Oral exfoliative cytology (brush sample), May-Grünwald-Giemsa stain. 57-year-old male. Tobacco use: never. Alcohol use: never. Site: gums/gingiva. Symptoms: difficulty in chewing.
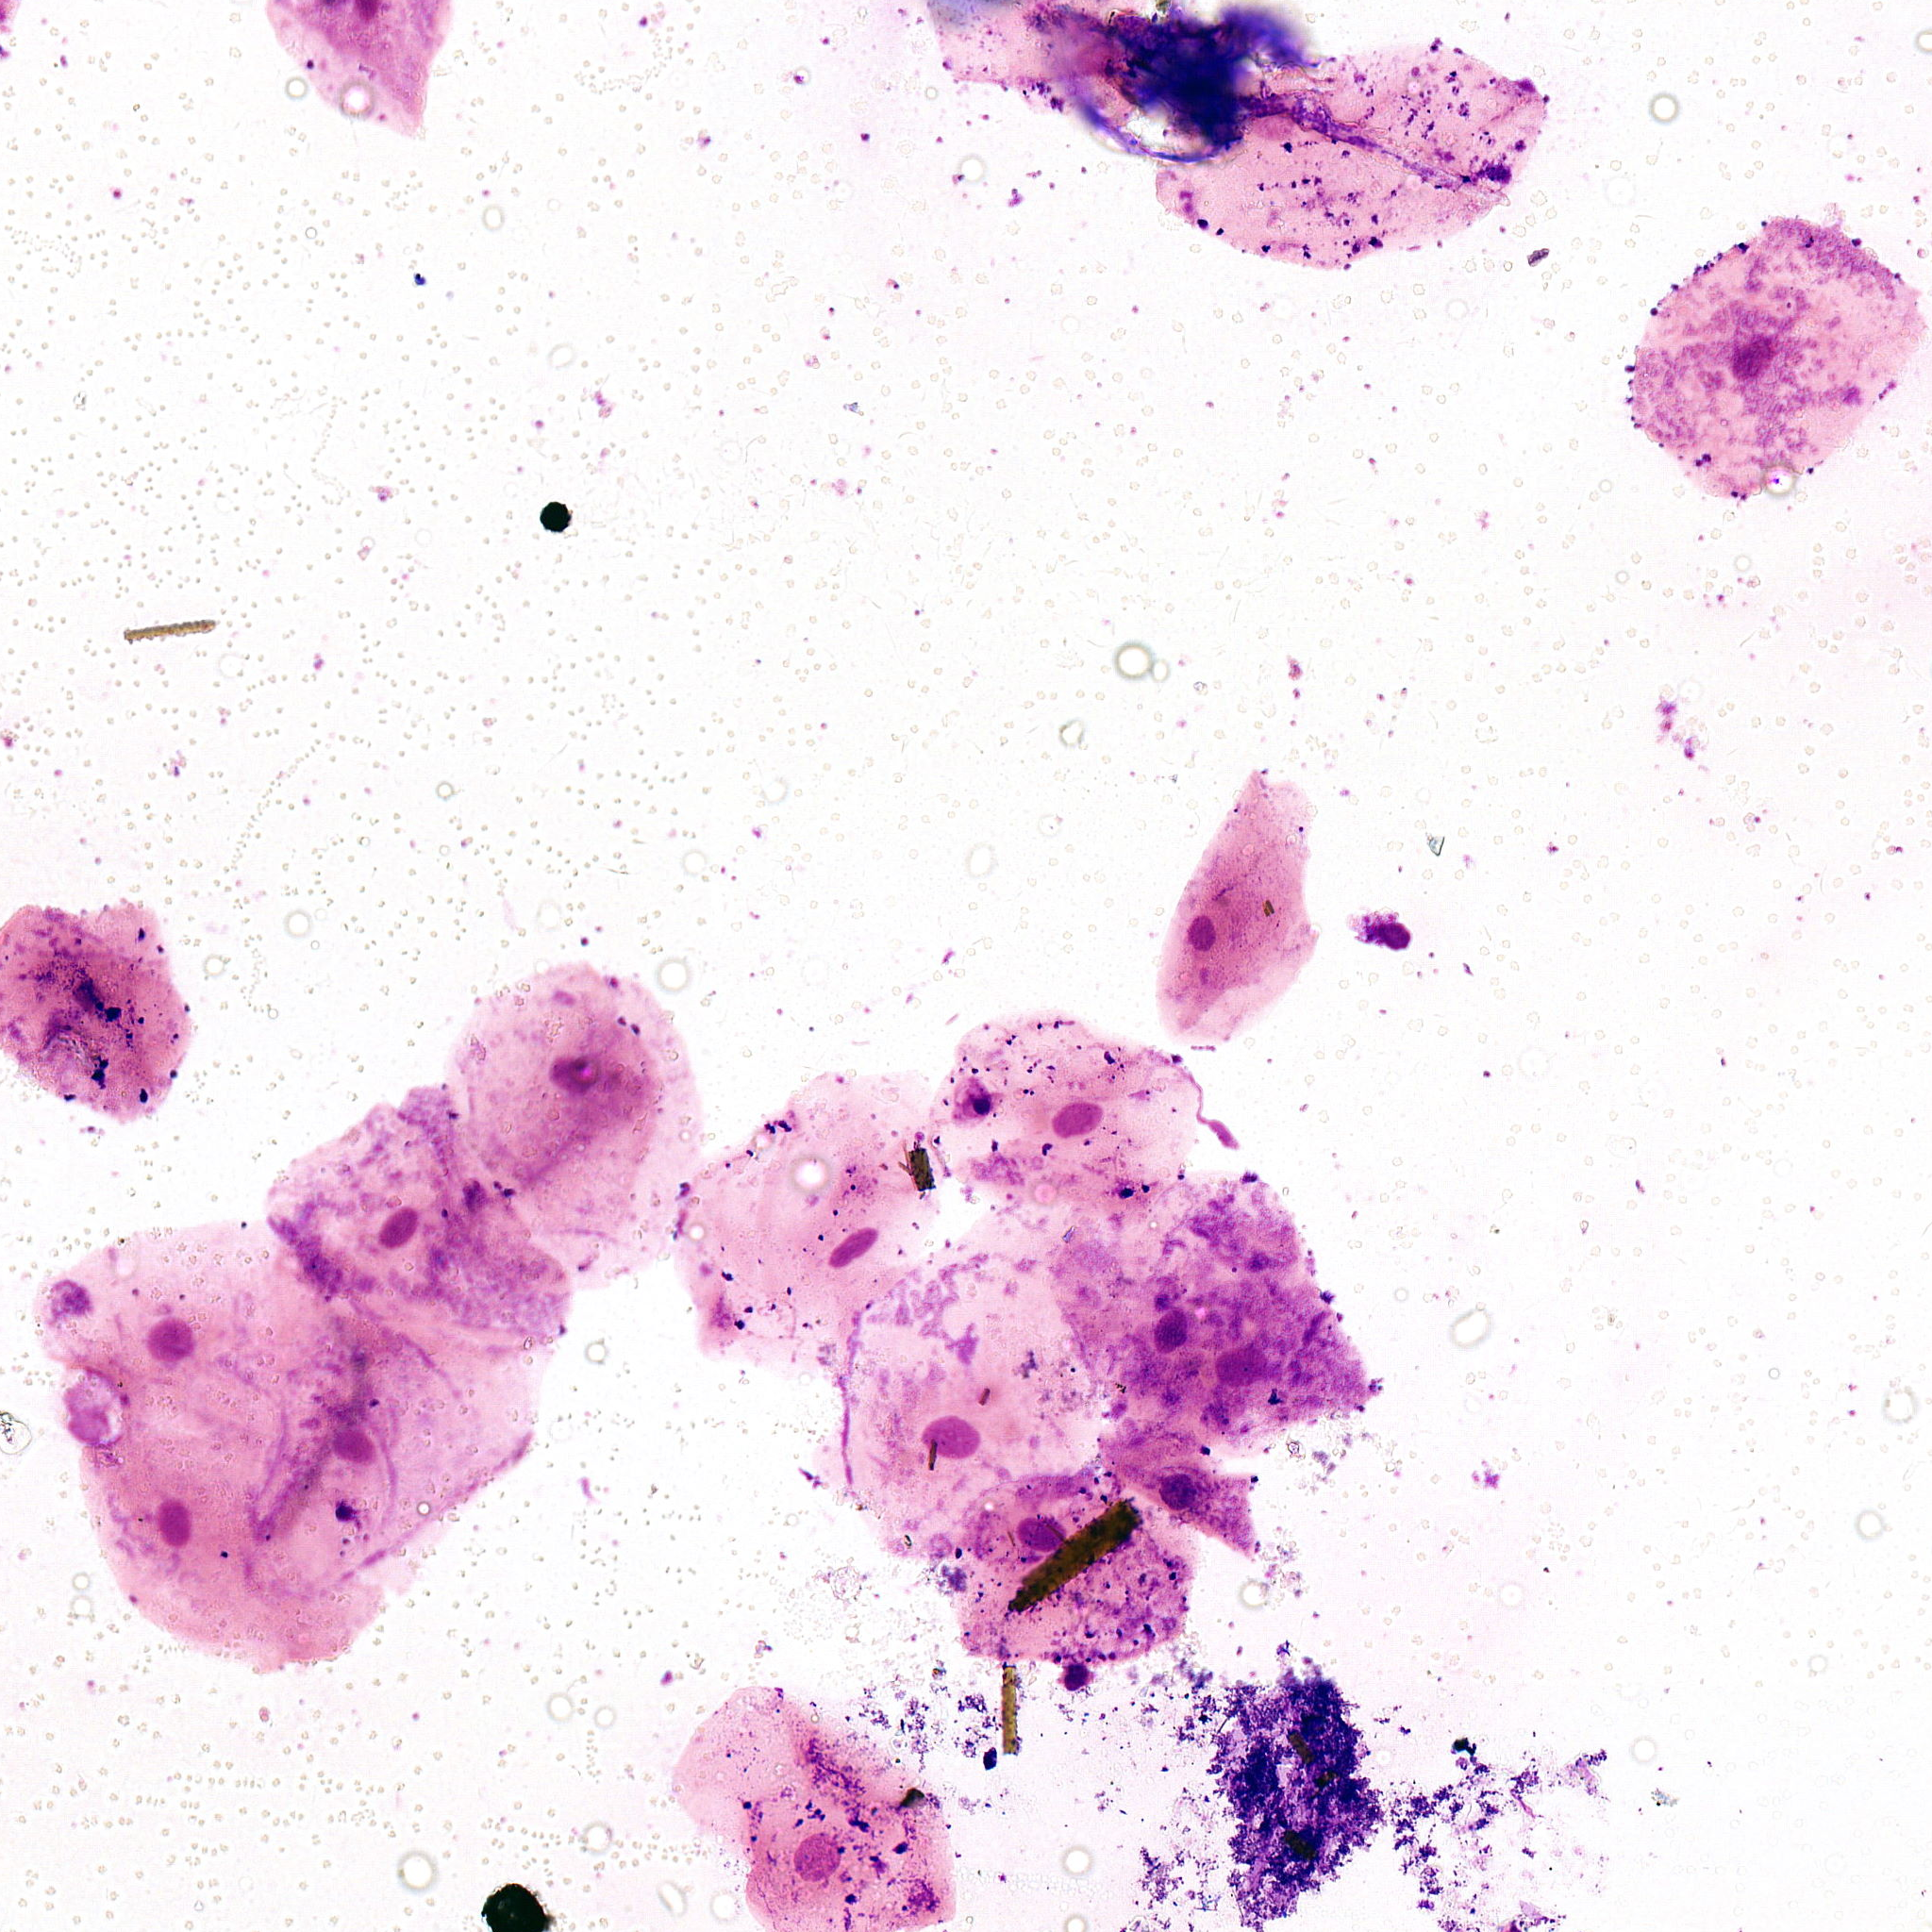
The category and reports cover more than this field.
Cytological category of the sample: I of IV, benign squamous cells without atypia.
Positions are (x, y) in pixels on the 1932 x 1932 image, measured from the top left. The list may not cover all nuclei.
Nuclei: (1752, 358); (1201, 933); (1076, 1119); (398, 1228); (853, 1248); (1170, 1331); (172, 1340); (1242, 1366); (951, 1436); (353, 1445); (1179, 1493); (174, 1522); (1039, 1532); (816, 1857)
First report, for the patient: Normal.
Second report, for this slide: Inflammation.